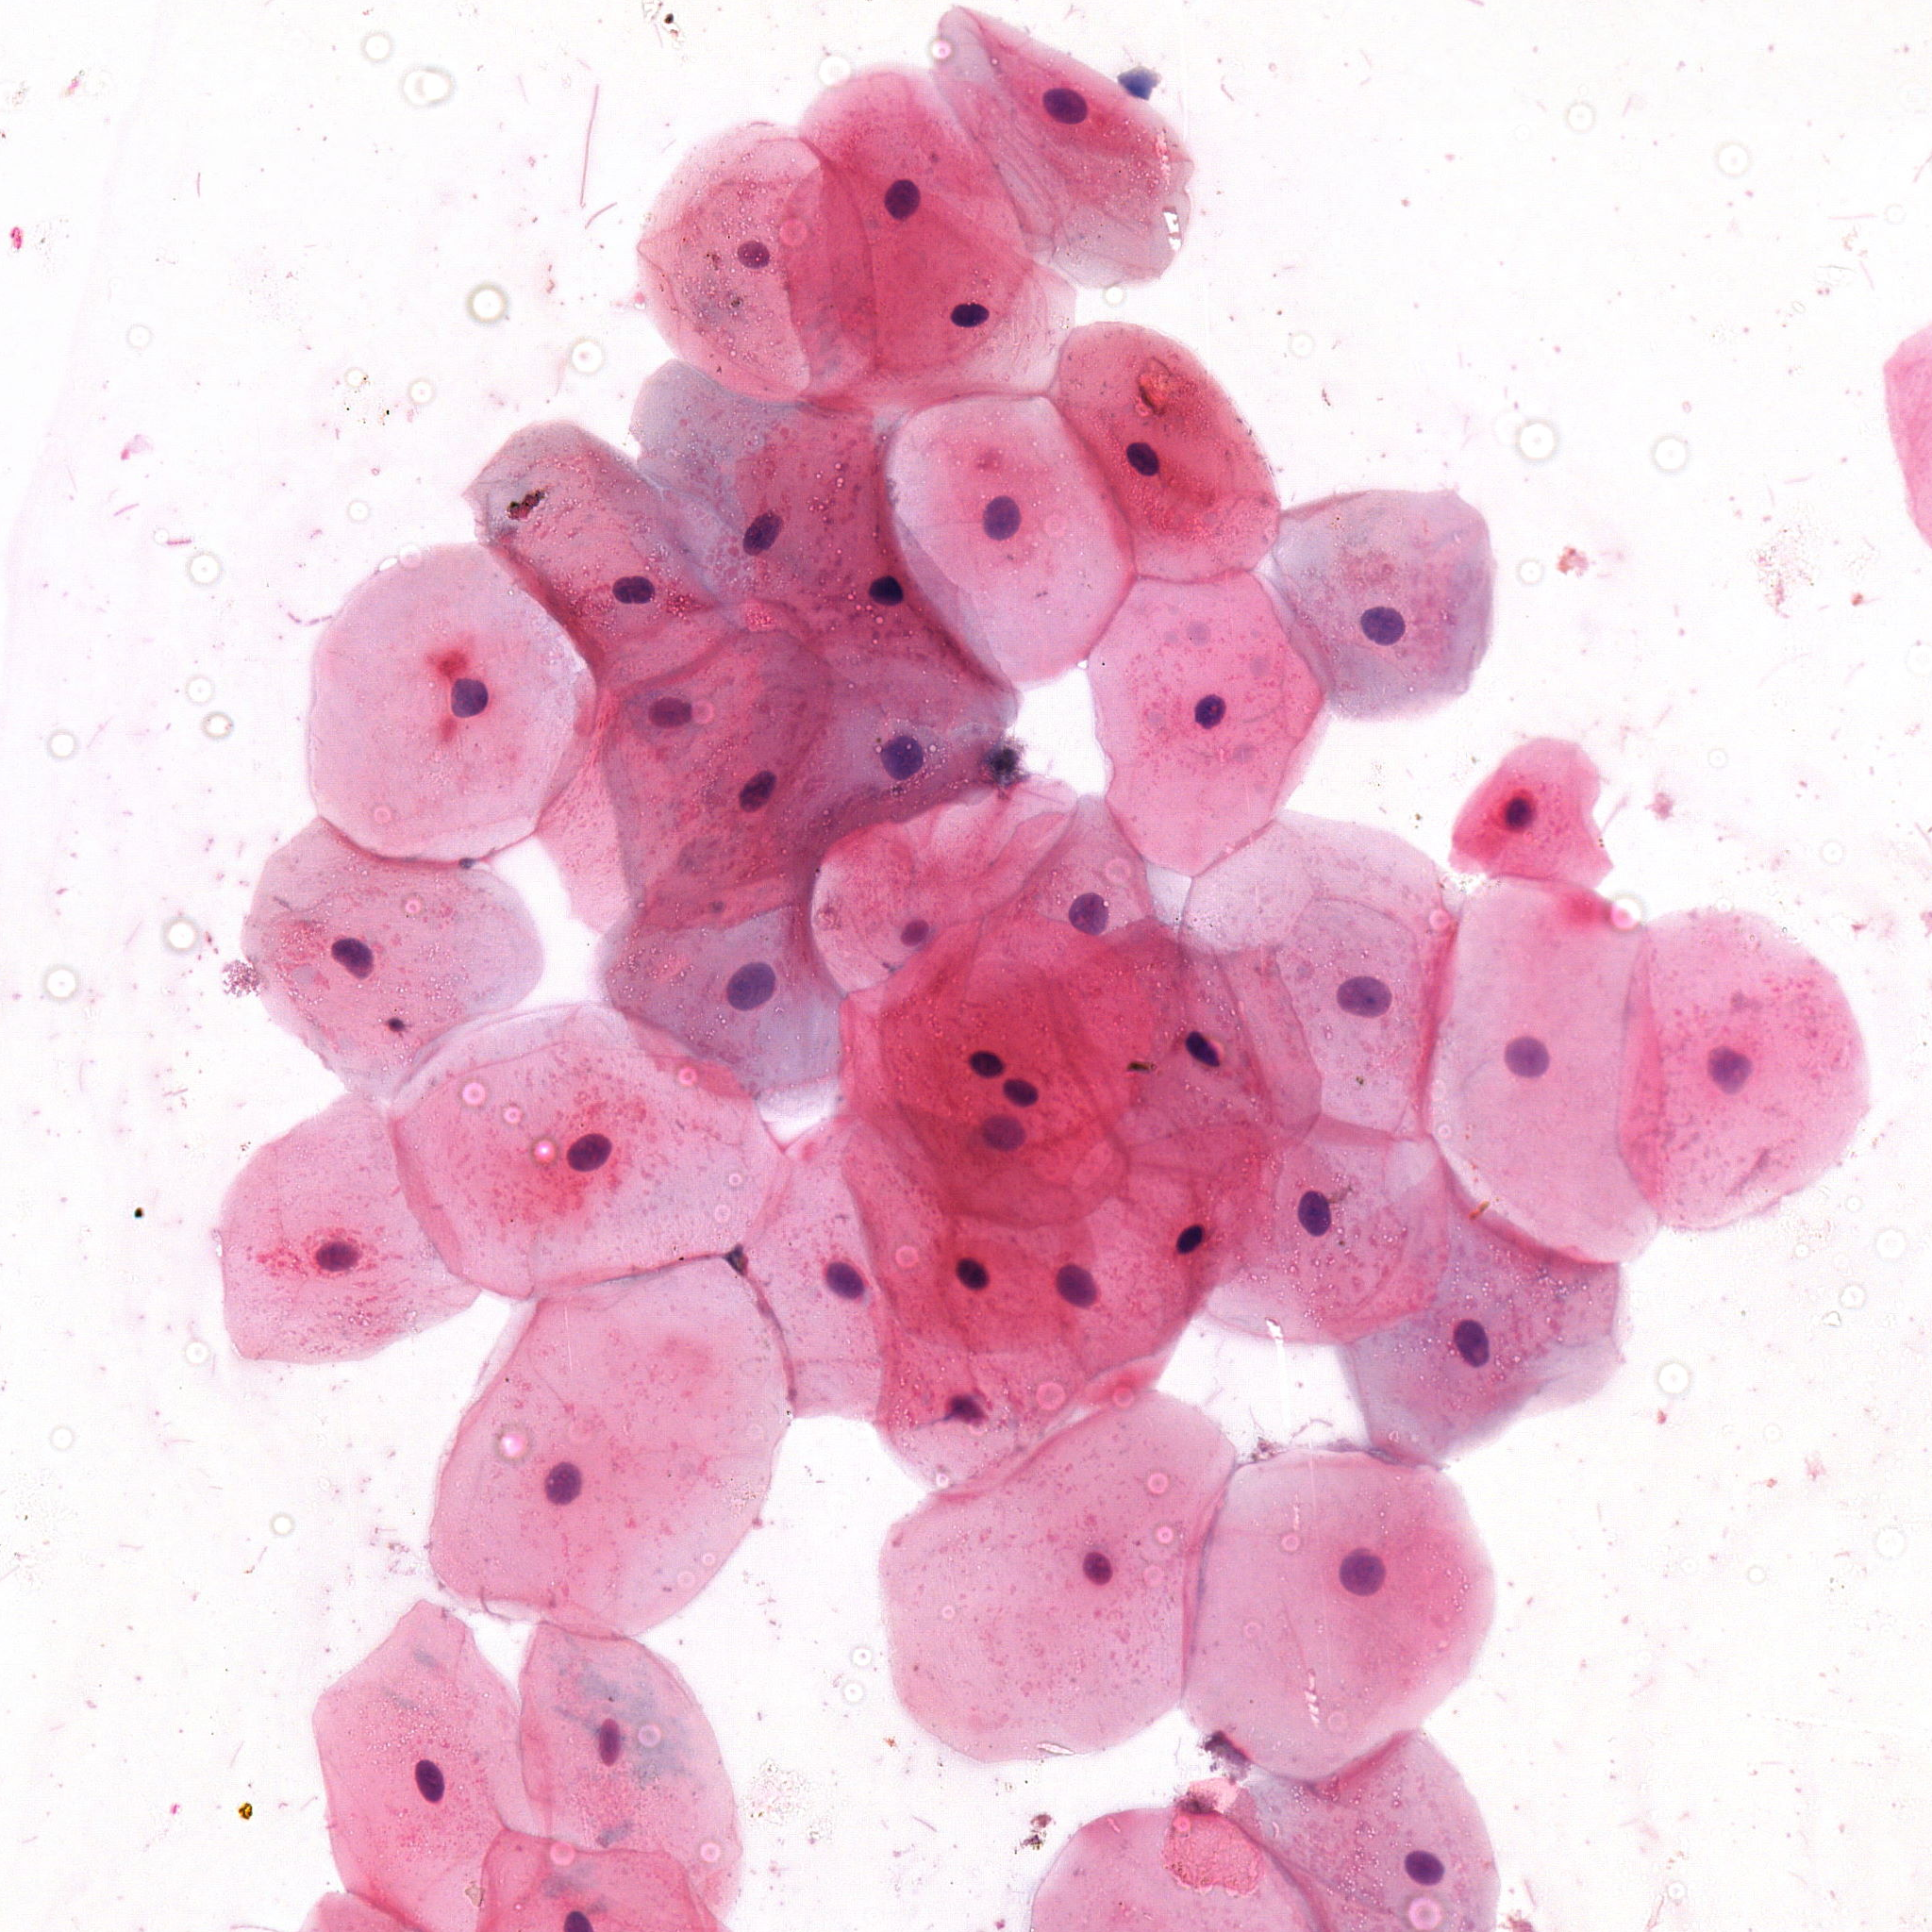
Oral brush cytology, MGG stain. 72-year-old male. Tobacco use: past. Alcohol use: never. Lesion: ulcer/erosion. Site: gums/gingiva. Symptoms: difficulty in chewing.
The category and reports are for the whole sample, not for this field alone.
Sample category I (scale I to IV): normal or benign squamous epithelial cells, no cytological atypia.
Patient's initial cytology report: Normal.
Review of this slide: NILM.
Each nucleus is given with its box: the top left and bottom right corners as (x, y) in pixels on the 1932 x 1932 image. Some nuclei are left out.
Nuclei: (1043, 87), (1087, 125); (885, 178), (920, 220); (736, 241), (771, 270); (950, 304), (990, 327); (1127, 441), (1158, 475); (986, 494), (1021, 541); (744, 511), (781, 557); (614, 576), (655, 604); (869, 575), (905, 608); (1361, 607), (1405, 646); (449, 677), (488, 718); (1193, 692), (1226, 730); (647, 696), (695, 730); (879, 738), (922, 779); (739, 773), (775, 812); (1505, 801), (1533, 827); (1070, 893), (1108, 935); (900, 919), (930, 948); (330, 937), (375, 981); (727, 962), (774, 1008); (1335, 977), (1391, 1017); (1187, 1033), (1219, 1066); (1504, 1035), (1551, 1077); (968, 1050), (1005, 1079); (1708, 1045), (1752, 1093); (1003, 1077), (1040, 1107); (984, 1114), (1026, 1148); (567, 1135), (613, 1173); (1295, 1190), (1332, 1238); (1174, 1224), (1206, 1257); (314, 1241), (360, 1272); (955, 1257), (988, 1291); (824, 1263), (865, 1299); (1055, 1264), (1100, 1308); (1454, 1317), (1490, 1366); (942, 1391), (988, 1428); (545, 1461), (580, 1506); (1080, 1551), (1113, 1586); (1340, 1547), (1384, 1597); (599, 1718), (622, 1767); (414, 1760), (445, 1804); (1405, 1849), (1444, 1887); (564, 1911), (594, 1932)